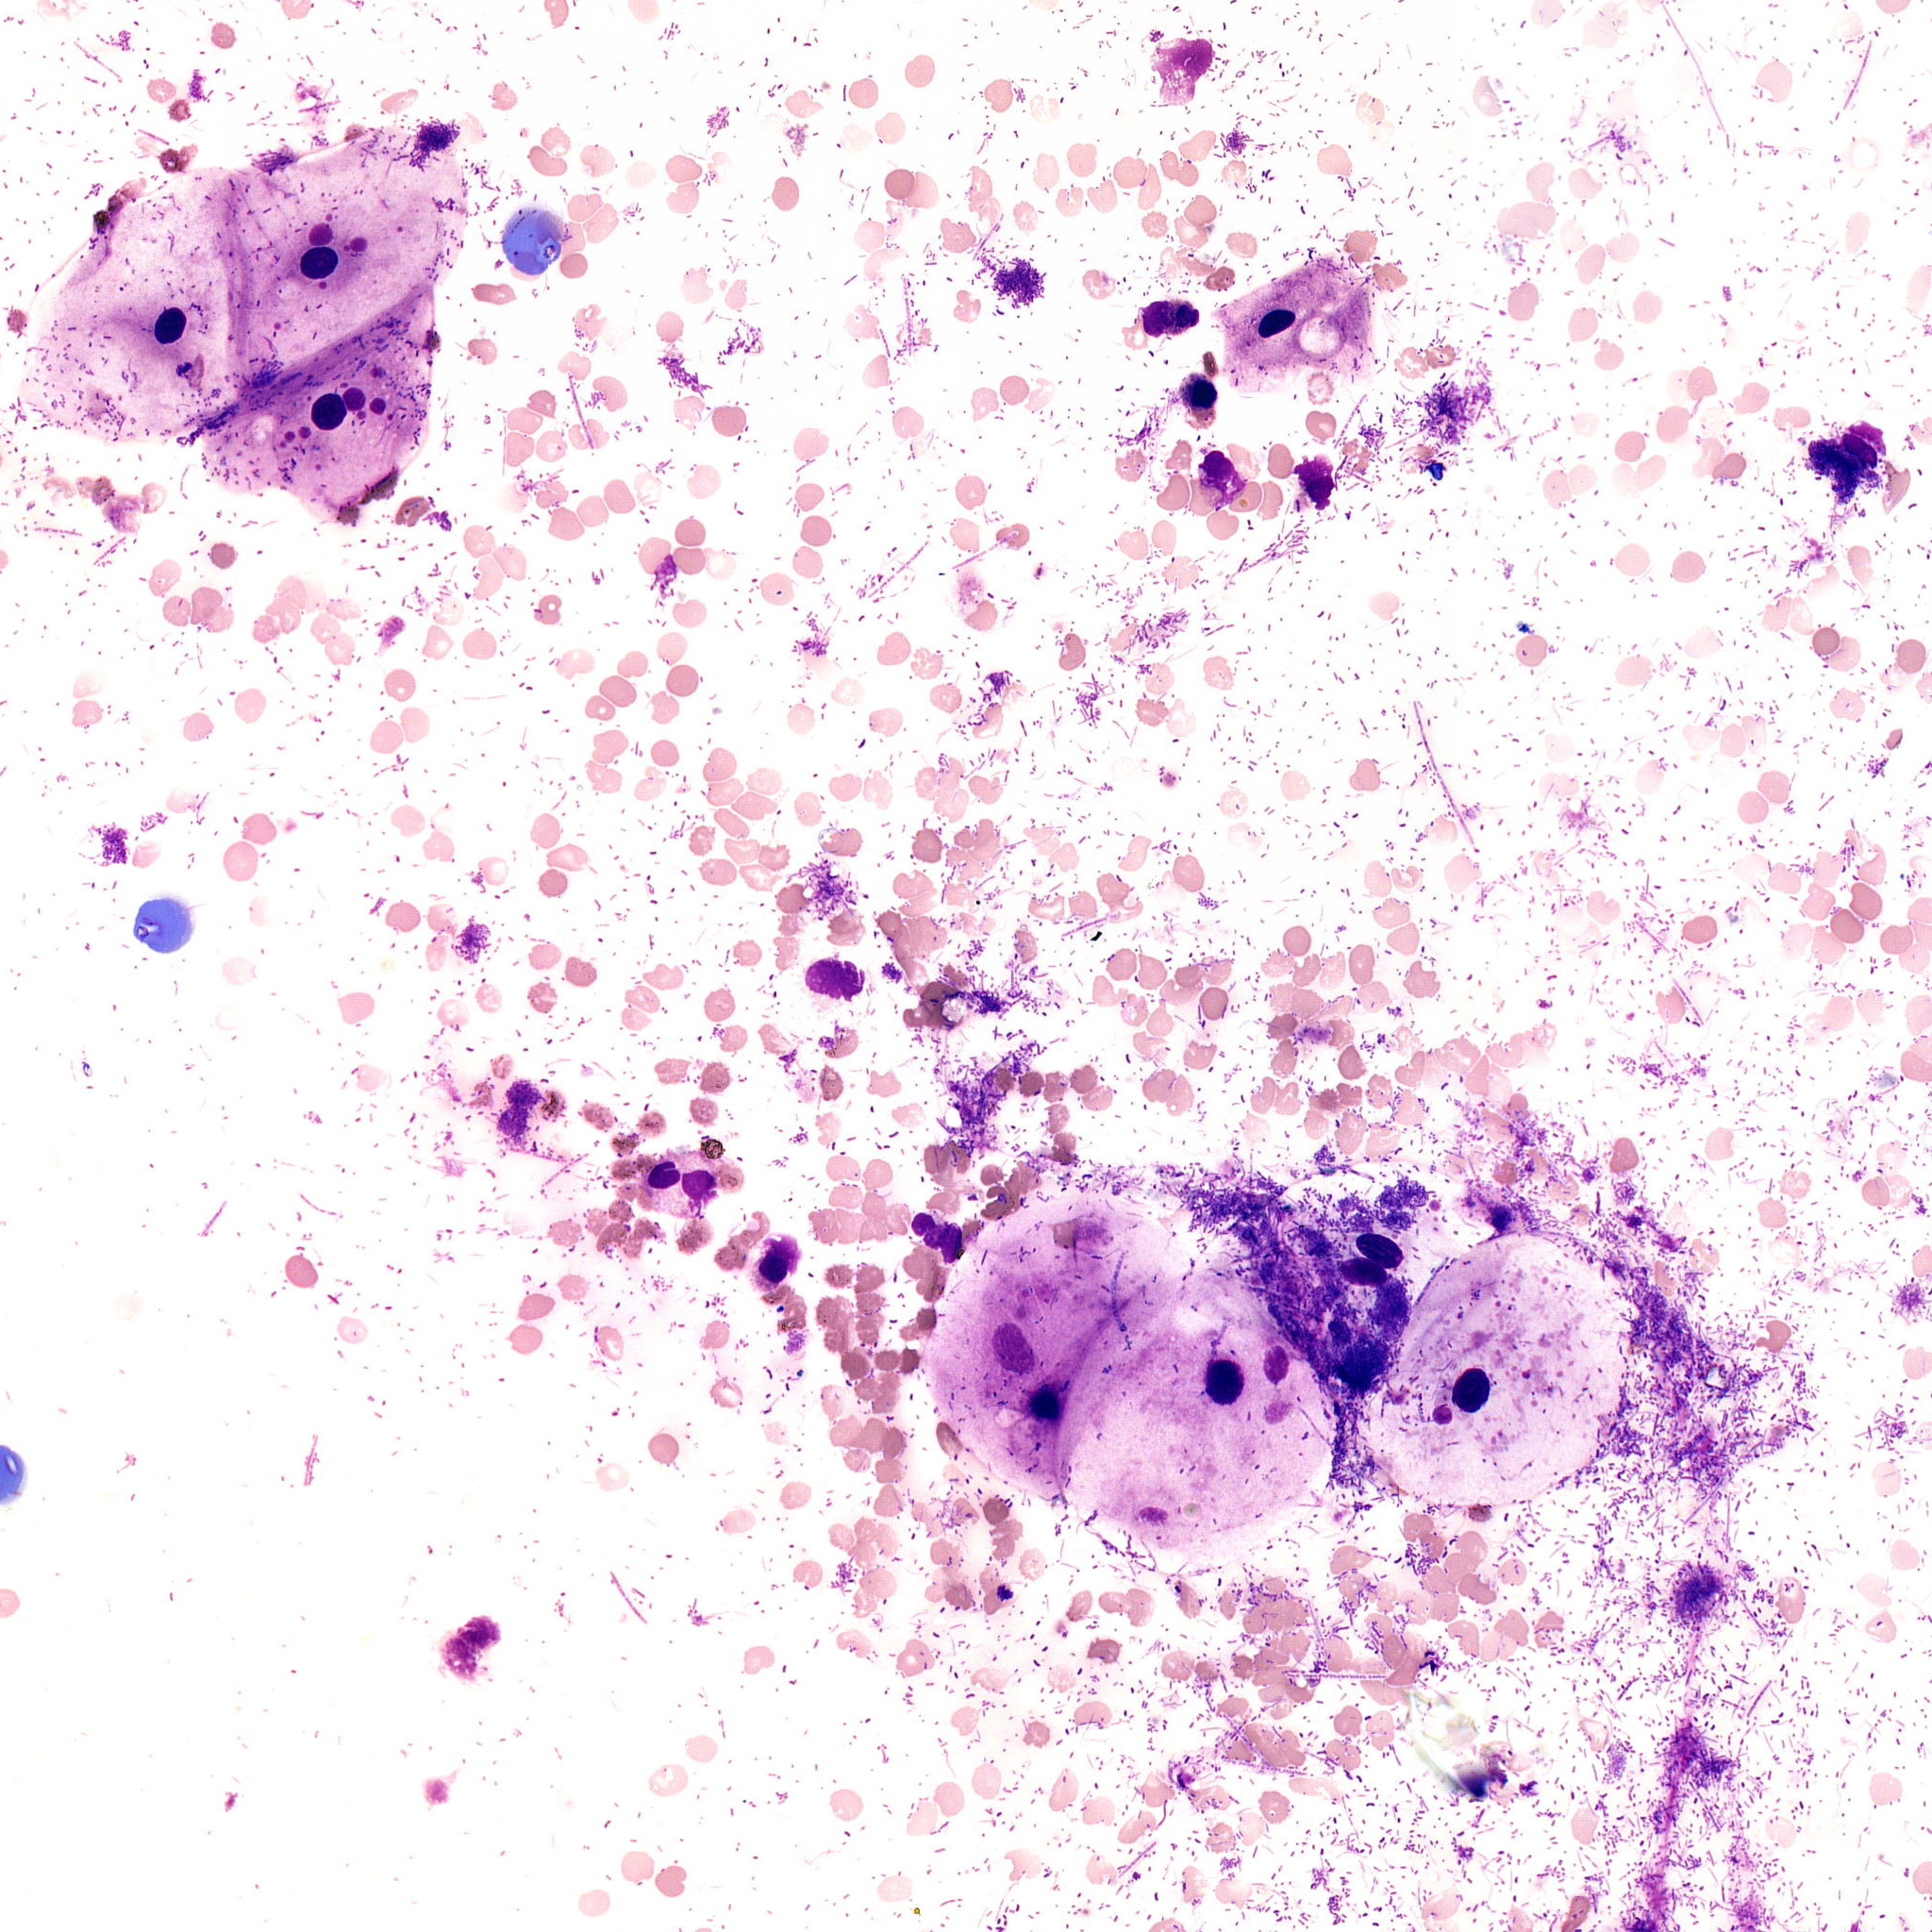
Oral brush cytology, May-Grünwald-Giemsa stain.
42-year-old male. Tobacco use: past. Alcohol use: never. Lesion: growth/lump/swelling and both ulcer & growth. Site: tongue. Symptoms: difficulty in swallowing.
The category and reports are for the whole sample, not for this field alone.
Cytological category of the sample: IV of IV, malignant cells with marked atypia.
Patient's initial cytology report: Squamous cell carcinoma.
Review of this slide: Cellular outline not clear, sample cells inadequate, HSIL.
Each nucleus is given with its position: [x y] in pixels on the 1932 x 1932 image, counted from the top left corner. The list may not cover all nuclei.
Nuclei: [319 262]; [1276 323]; [170 325]; [328 411]; [1379 1251]; [1365 1272]; [1013 1349]; [1224 1382]; [1471 1390]